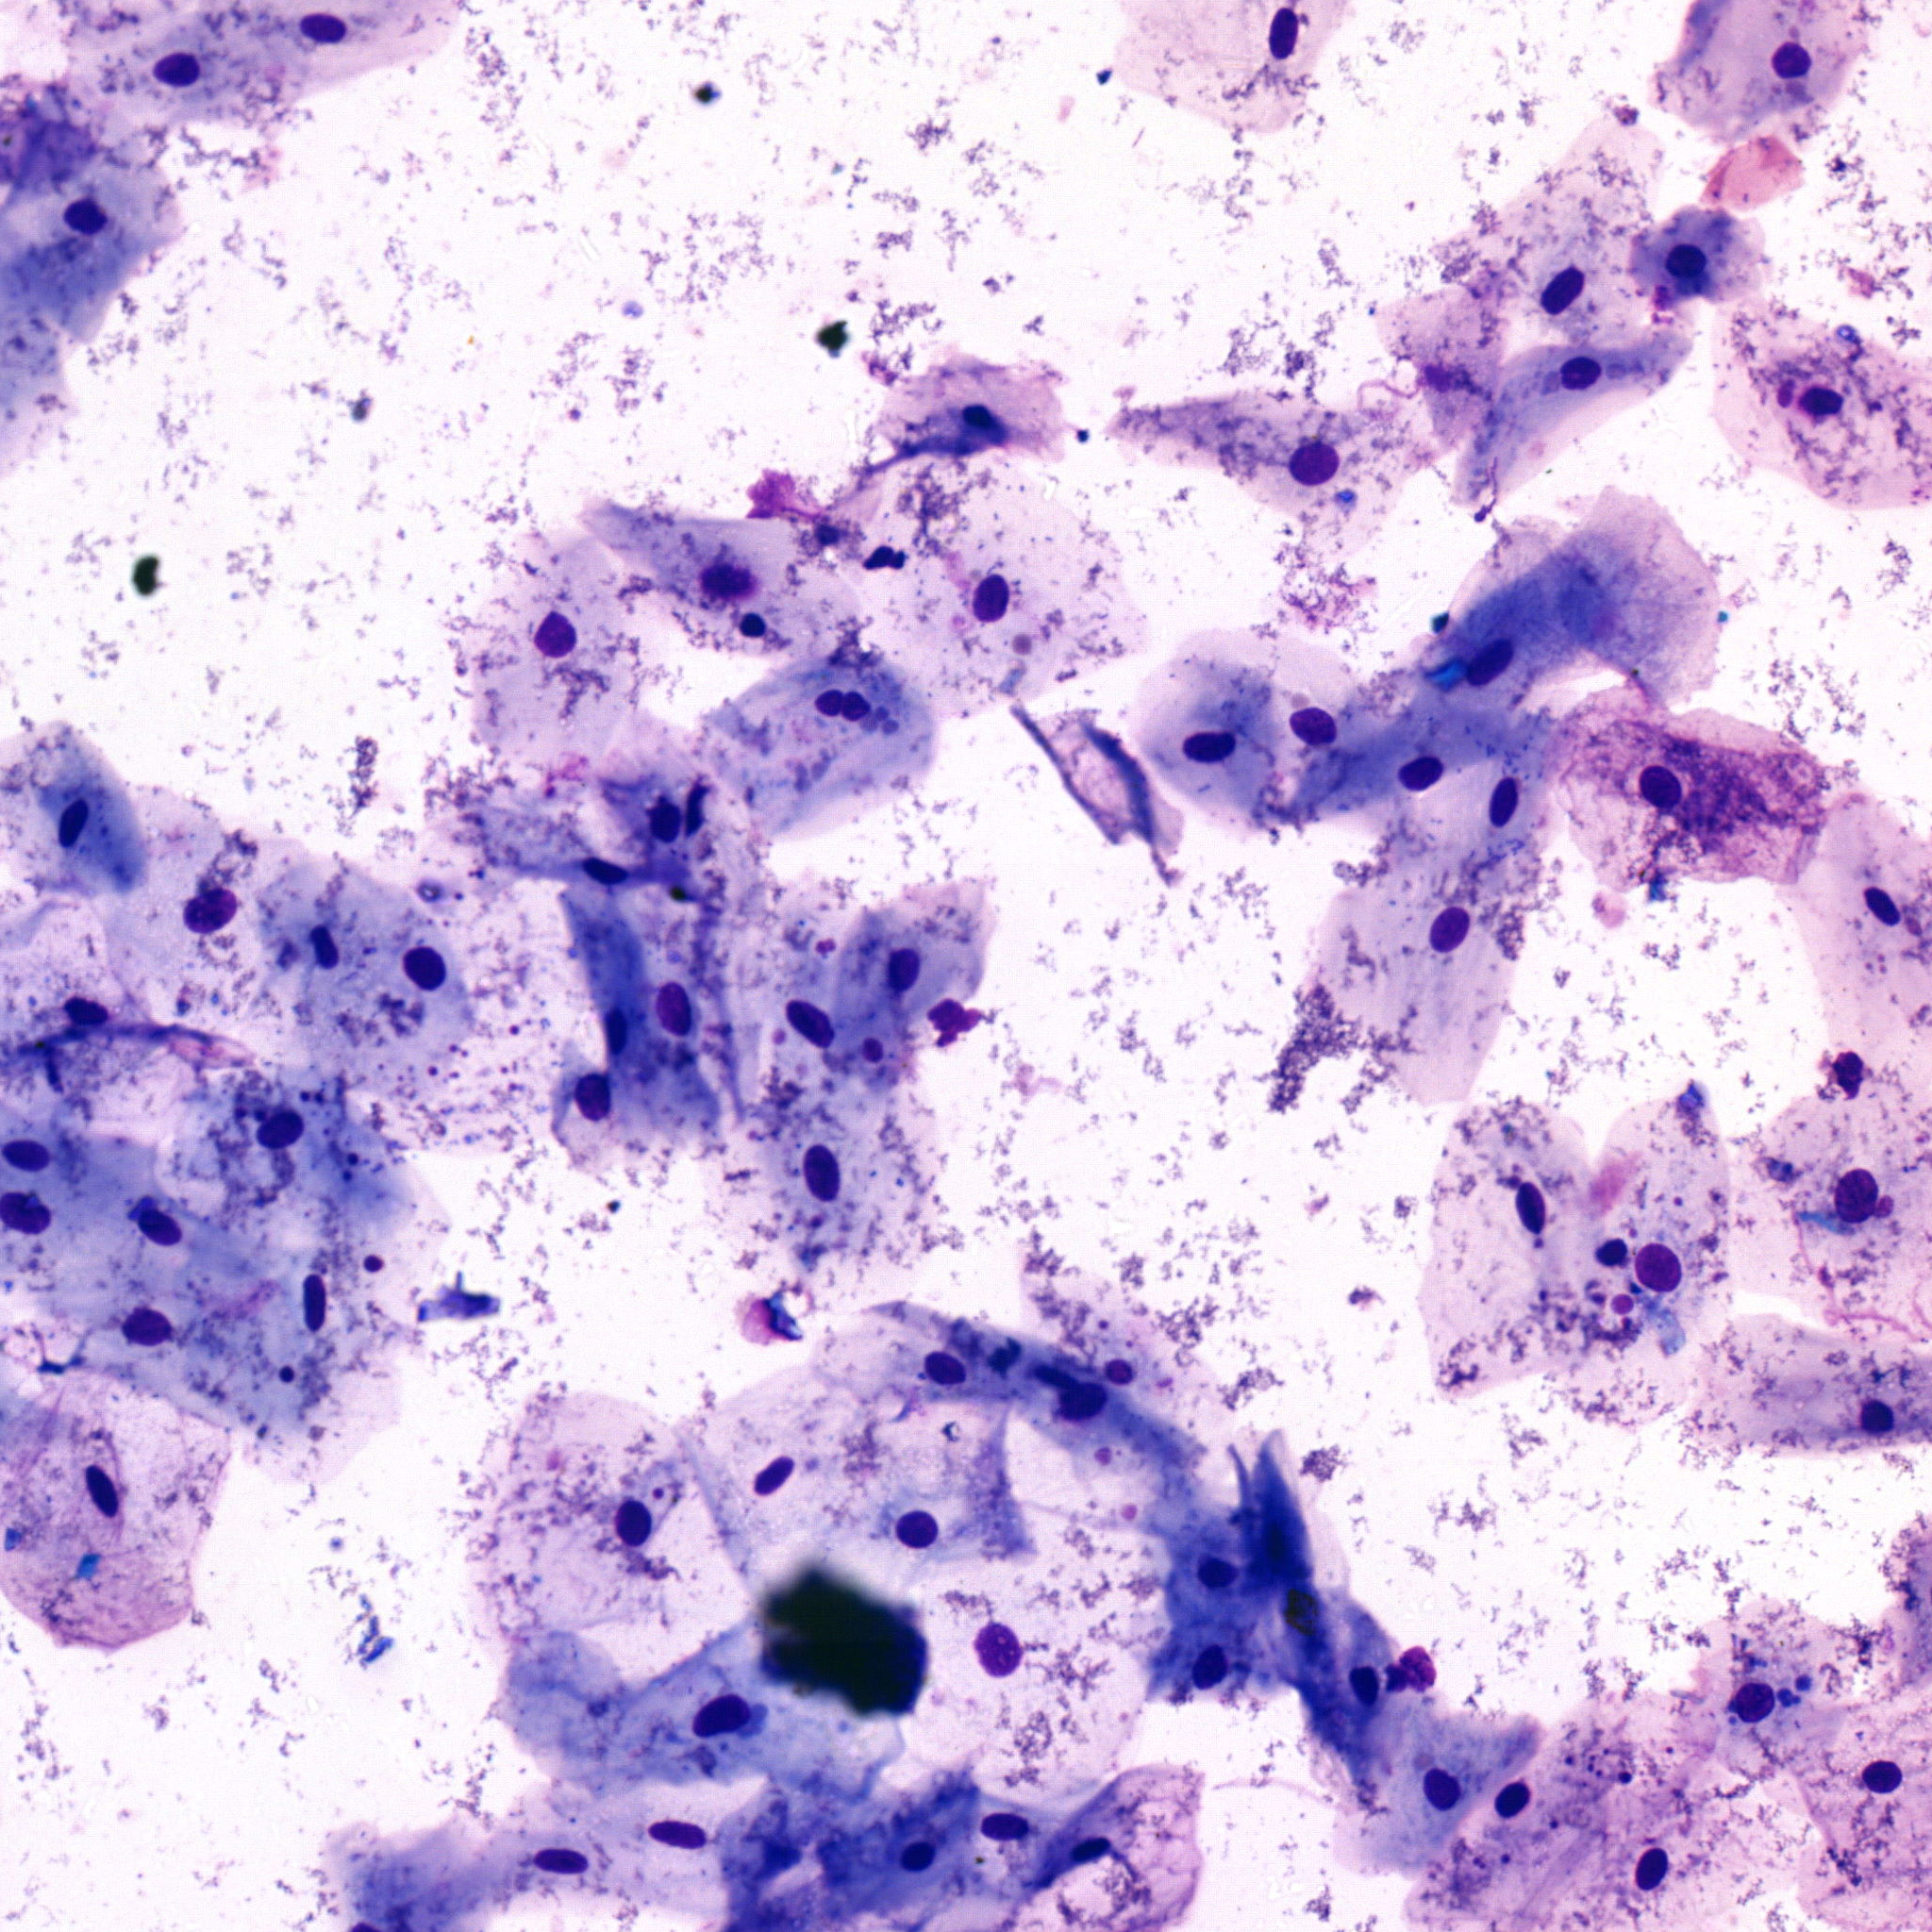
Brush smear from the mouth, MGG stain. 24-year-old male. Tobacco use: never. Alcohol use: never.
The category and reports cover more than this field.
Cytological category of the sample: I of IV, benign squamous cells without atypia.
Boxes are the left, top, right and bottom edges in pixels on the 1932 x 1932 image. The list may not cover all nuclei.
Nuclei: left=299, top=13, right=347, bottom=44; left=1268, top=8, right=1299, bottom=61; left=1773, top=41, right=1812, bottom=78; left=154, top=52, right=202, bottom=89; left=63, top=196, right=108, bottom=236; left=1666, top=244, right=1707, bottom=279; left=1541, top=264, right=1586, bottom=315; left=1559, top=357, right=1602, bottom=391; left=1799, top=386, right=1844, bottom=415; left=962, top=404, right=993, bottom=427; left=1288, top=443, right=1340, bottom=487; left=972, top=574, right=1009, bottom=624; left=533, top=612, right=576, bottom=658; left=1468, top=637, right=1513, bottom=688; left=1288, top=707, right=1338, bottom=746; left=1182, top=731, right=1236, bottom=764; left=1398, top=756, right=1442, bottom=792; left=1639, top=764, right=1682, bottom=810; left=1490, top=775, right=1518, bottom=829; left=58, top=798, right=89, bottom=849; left=582, top=857, right=628, bottom=887; left=1863, top=886, right=1902, bottom=925; left=184, top=891, right=237, bottom=932; left=1428, top=907, right=1471, bottom=955; left=402, top=945, right=448, bottom=993; left=888, top=947, right=920, bottom=992; left=655, top=981, right=693, bottom=1037; left=785, top=998, right=836, bottom=1048; left=603, top=1008, right=627, bottom=1057; left=575, top=1072, right=611, bottom=1123; left=256, top=1109, right=305, bottom=1151; left=2, top=1141, right=50, bottom=1174; left=802, top=1142, right=841, bottom=1203; left=1835, top=1169, right=1880, bottom=1224; left=1515, top=1180, right=1548, bottom=1235; left=0, top=1191, right=53, bottom=1234; left=1634, top=1242, right=1682, bottom=1292; left=302, top=1273, right=326, bottom=1334; left=121, top=1307, right=172, bottom=1347; left=924, top=1351, right=967, bottom=1386; left=1058, top=1380, right=1108, bottom=1421; left=1861, top=1400, right=1897, bottom=1435; left=754, top=1455, right=795, bottom=1499; left=83, top=1464, right=119, bottom=1519; left=615, top=1500, right=653, bottom=1548; left=895, top=1510, right=939, bottom=1548; left=1196, top=1556, right=1238, bottom=1590; left=975, top=1624, right=1021, bottom=1674; left=1192, top=1643, right=1229, bottom=1690; left=1349, top=1667, right=1378, bottom=1707; left=1728, top=1682, right=1776, bottom=1724; left=691, top=1694, right=752, bottom=1737; left=1862, top=1759, right=1902, bottom=1794; left=1424, top=1767, right=1461, bottom=1811; left=1494, top=1780, right=1532, bottom=1821; left=980, top=1813, right=1028, bottom=1840; left=648, top=1820, right=708, bottom=1850; left=1071, top=1836, right=1110, bottom=1862; left=901, top=1841, right=936, bottom=1874; left=533, top=1849, right=590, bottom=1875; left=1635, top=1847, right=1668, bottom=1890
Original report on the patient: Normal.
Later read of this slide: Normal.